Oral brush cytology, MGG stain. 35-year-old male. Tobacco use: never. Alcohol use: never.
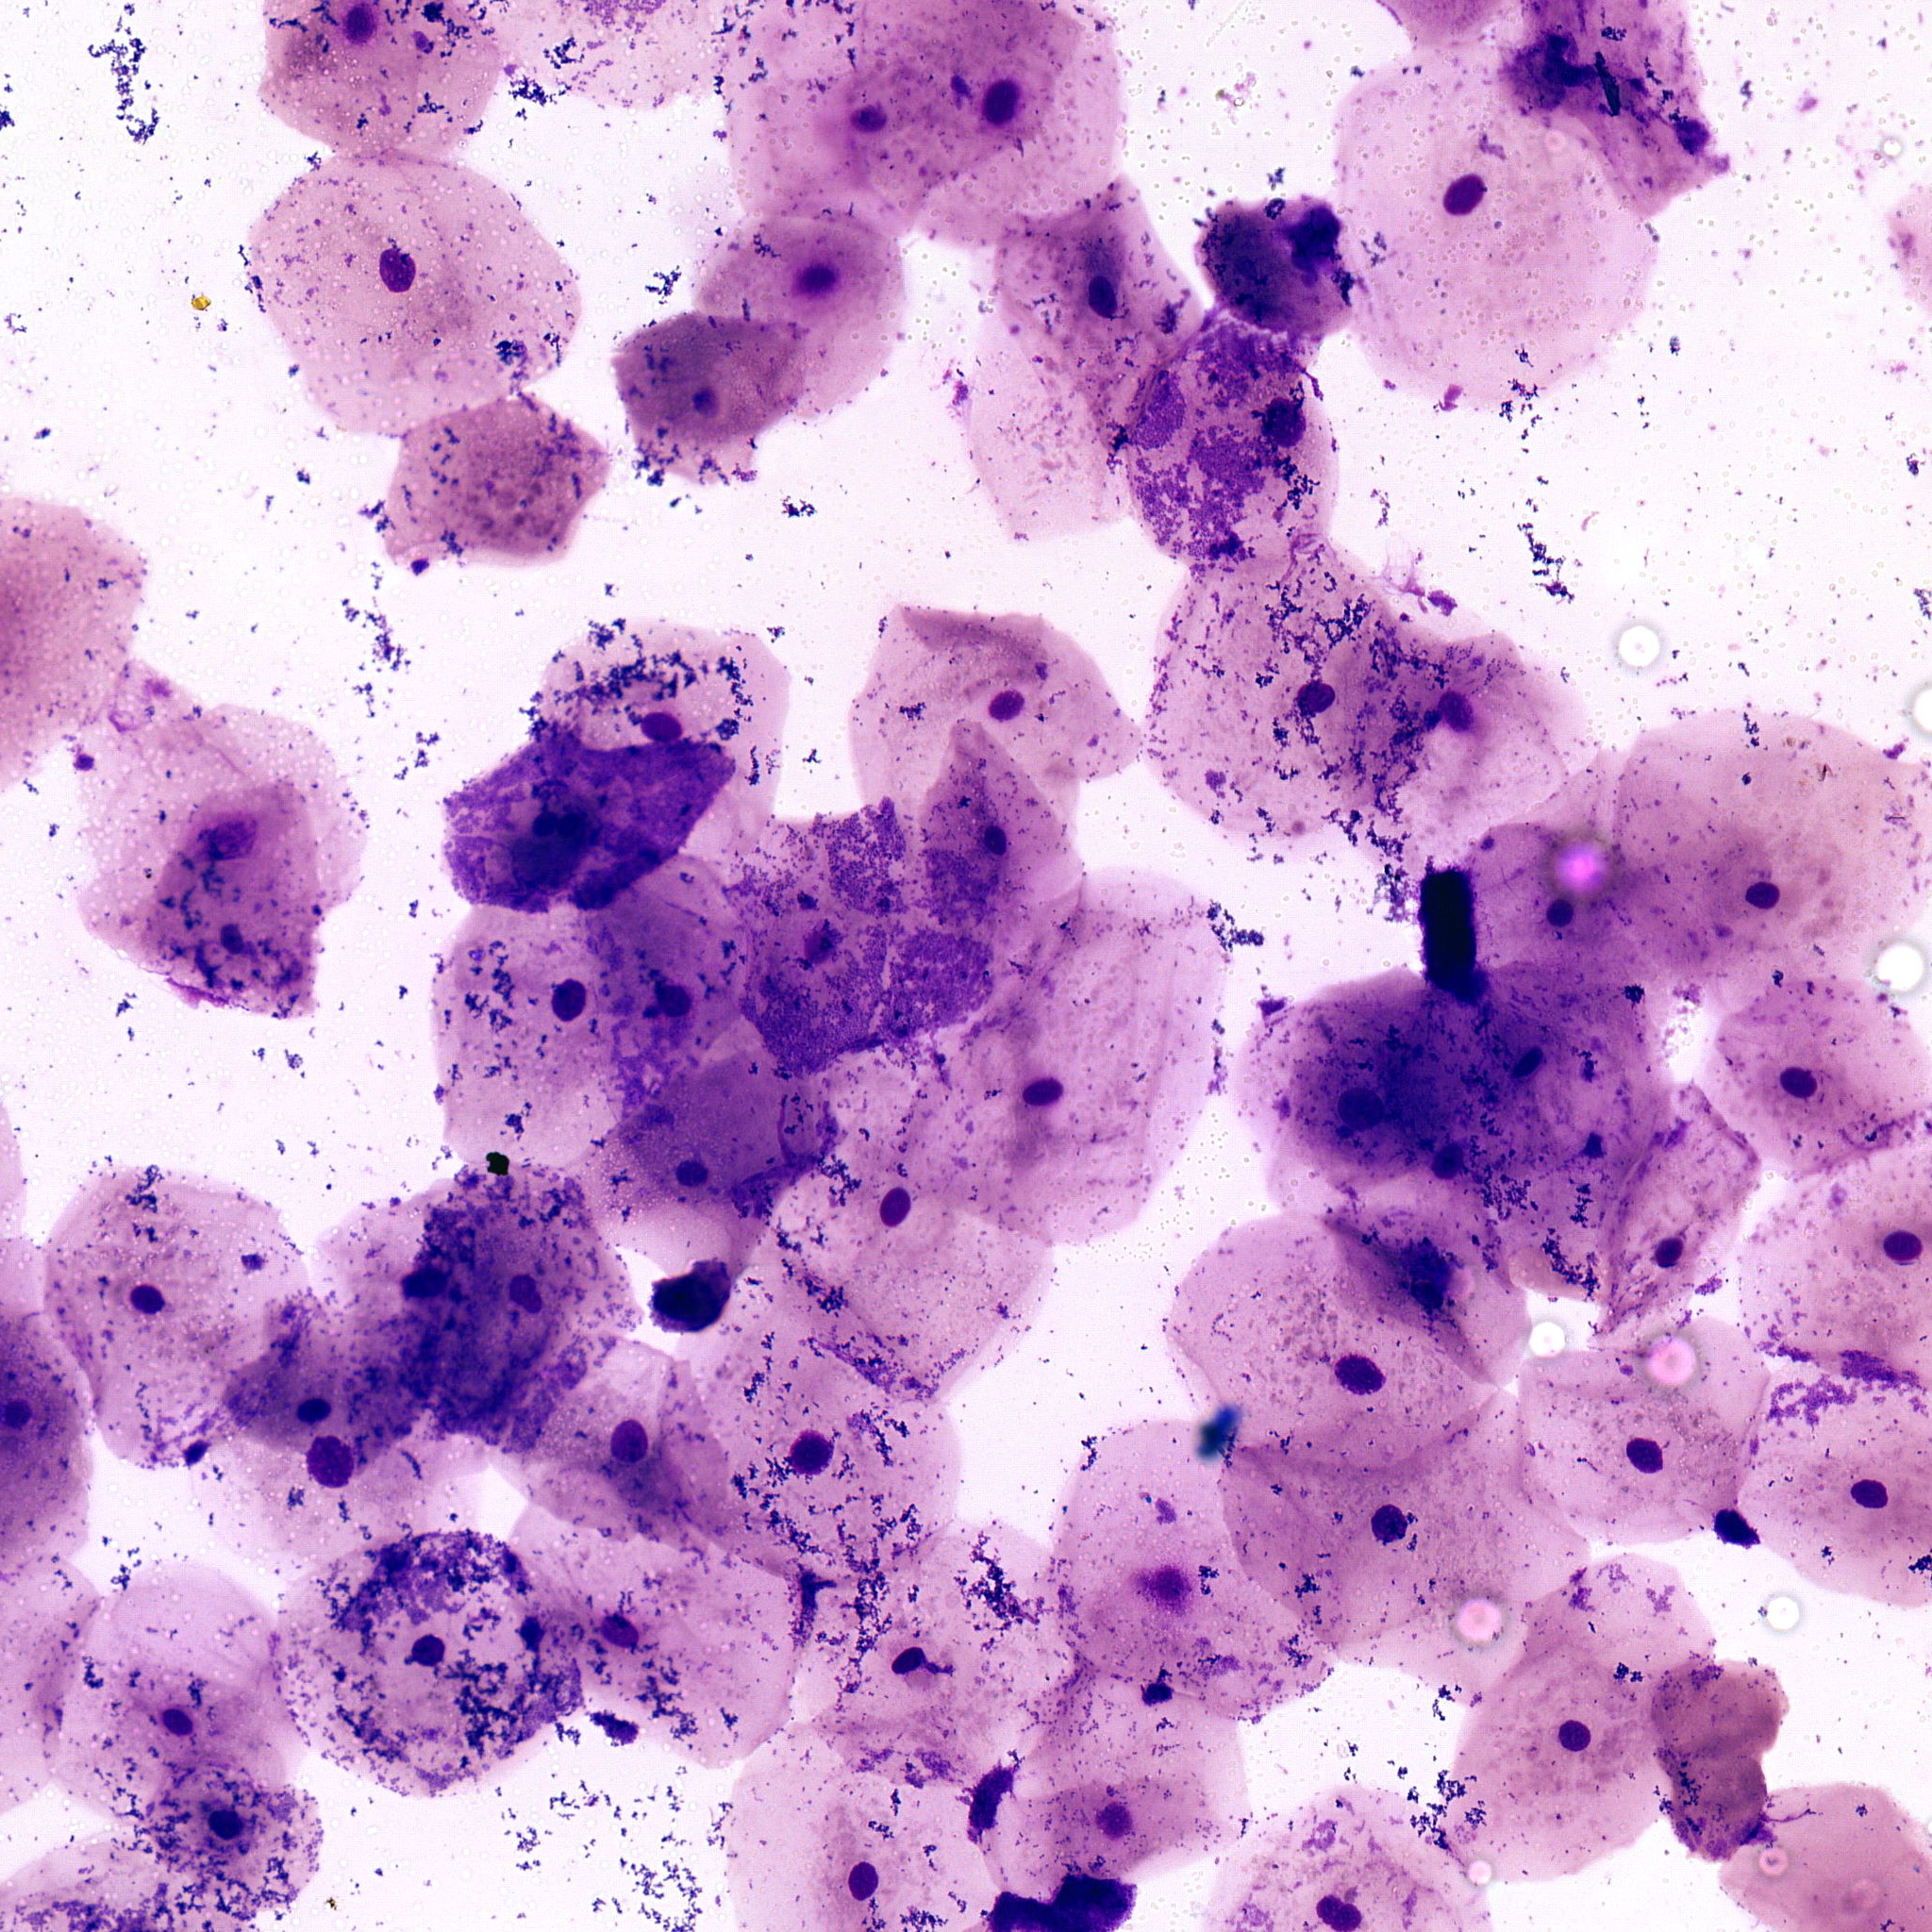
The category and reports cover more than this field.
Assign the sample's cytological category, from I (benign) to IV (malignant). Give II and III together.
Category I: benign squamous cells without atypia.
Patient's initial cytology report: Normal.
Review of this slide: NILM.
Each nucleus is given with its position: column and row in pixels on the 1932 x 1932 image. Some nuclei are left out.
Nuclei: column 359, row 22; column 1001, row 103; column 869, row 118; column 1464, row 195; column 397, row 269; column 816, row 280; column 1103, row 297; column 705, row 401; column 1284, row 422; column 1316, row 701; column 1006, row 705; column 1453, row 711; column 661, row 727; column 995, row 840; column 233, row 840; column 1762, row 895; column 1560, row 914; column 569, row 999; column 673, row 999; column 1798, row 1083; column 1042, row 1092; column 1360, row 1108; column 1447, row 1160; column 692, row 1173; column 895, row 1207; column 1902, row 1246; column 1668, row 1251; column 425, row 1282; column 525, row 1293; column 147, row 1299; column 1359, row 1374; column 314, row 1411; column 16, row 1414; column 629, row 1441; column 809, row 1452; column 1644, row 1456; column 330, row 1462; column 1868, row 1494; column 1391, row 1524; column 1168, row 1586; column 618, row 1631; column 430, row 1651; column 909, row 1661; column 176, row 1721; column 1574, row 1736; column 1114, row 1819; column 225, row 1823; column 863, row 1881; column 1339, row 1913